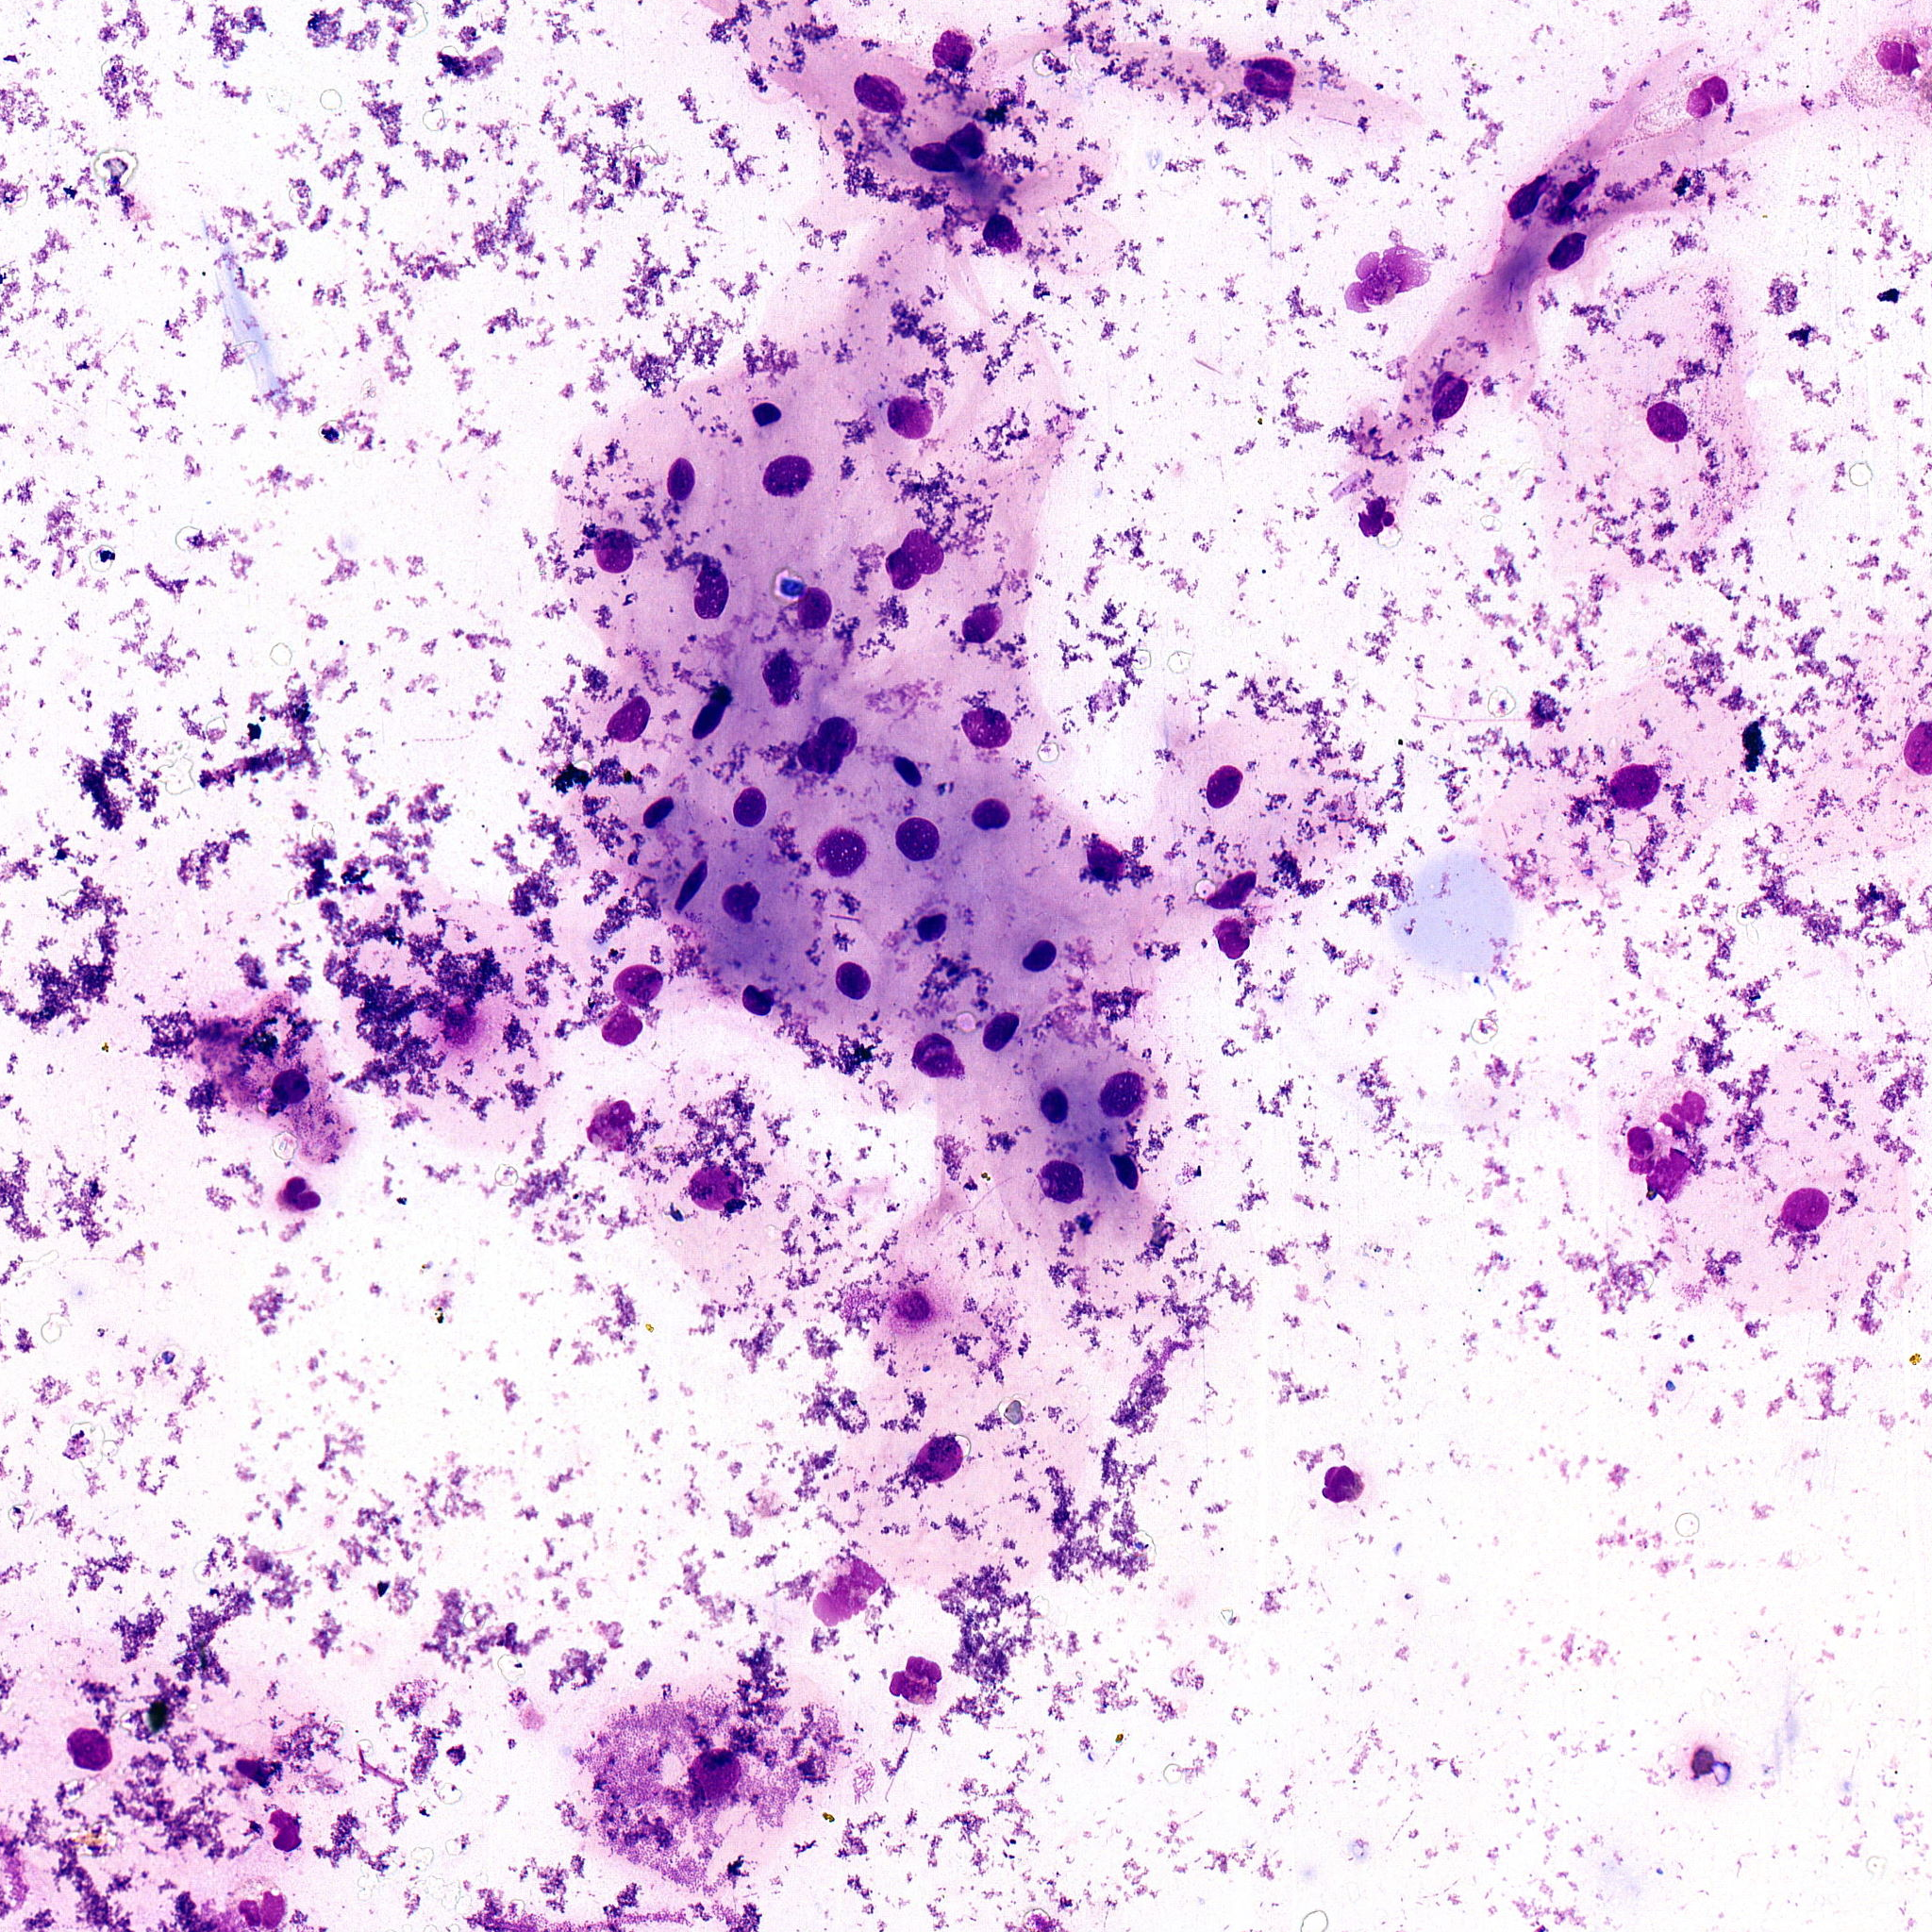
Oral brush cytology, MGG stain.
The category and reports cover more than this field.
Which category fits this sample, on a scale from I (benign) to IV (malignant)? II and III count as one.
Category II or III: changes from mild to suspicious, short of a definite malignant diagnosis.
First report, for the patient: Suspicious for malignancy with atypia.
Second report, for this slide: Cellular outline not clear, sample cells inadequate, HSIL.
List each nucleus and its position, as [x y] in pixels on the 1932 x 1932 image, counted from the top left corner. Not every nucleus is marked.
Nuclei: [880 93]; [937 158]; [1567 252]; [910 417]; [787 475]; [681 479]; [614 551]; [922 552]; [711 593]; [814 608]; [982 624]; [783 678]; [628 718]; [987 729]; [821 756]; [1224 786]; [1633 788]; [749 808]; [991 814]; [917 839]; [841 854]; [1104 860]; [741 902]; [932 928]; [1039 955]; [853 981]; [1001 1032]; [291 1085]; [1122 1093]; [1055 1106]; [1061 1181]; [1805 1210]; [912 1305]; [937 1459]; [716 1775]